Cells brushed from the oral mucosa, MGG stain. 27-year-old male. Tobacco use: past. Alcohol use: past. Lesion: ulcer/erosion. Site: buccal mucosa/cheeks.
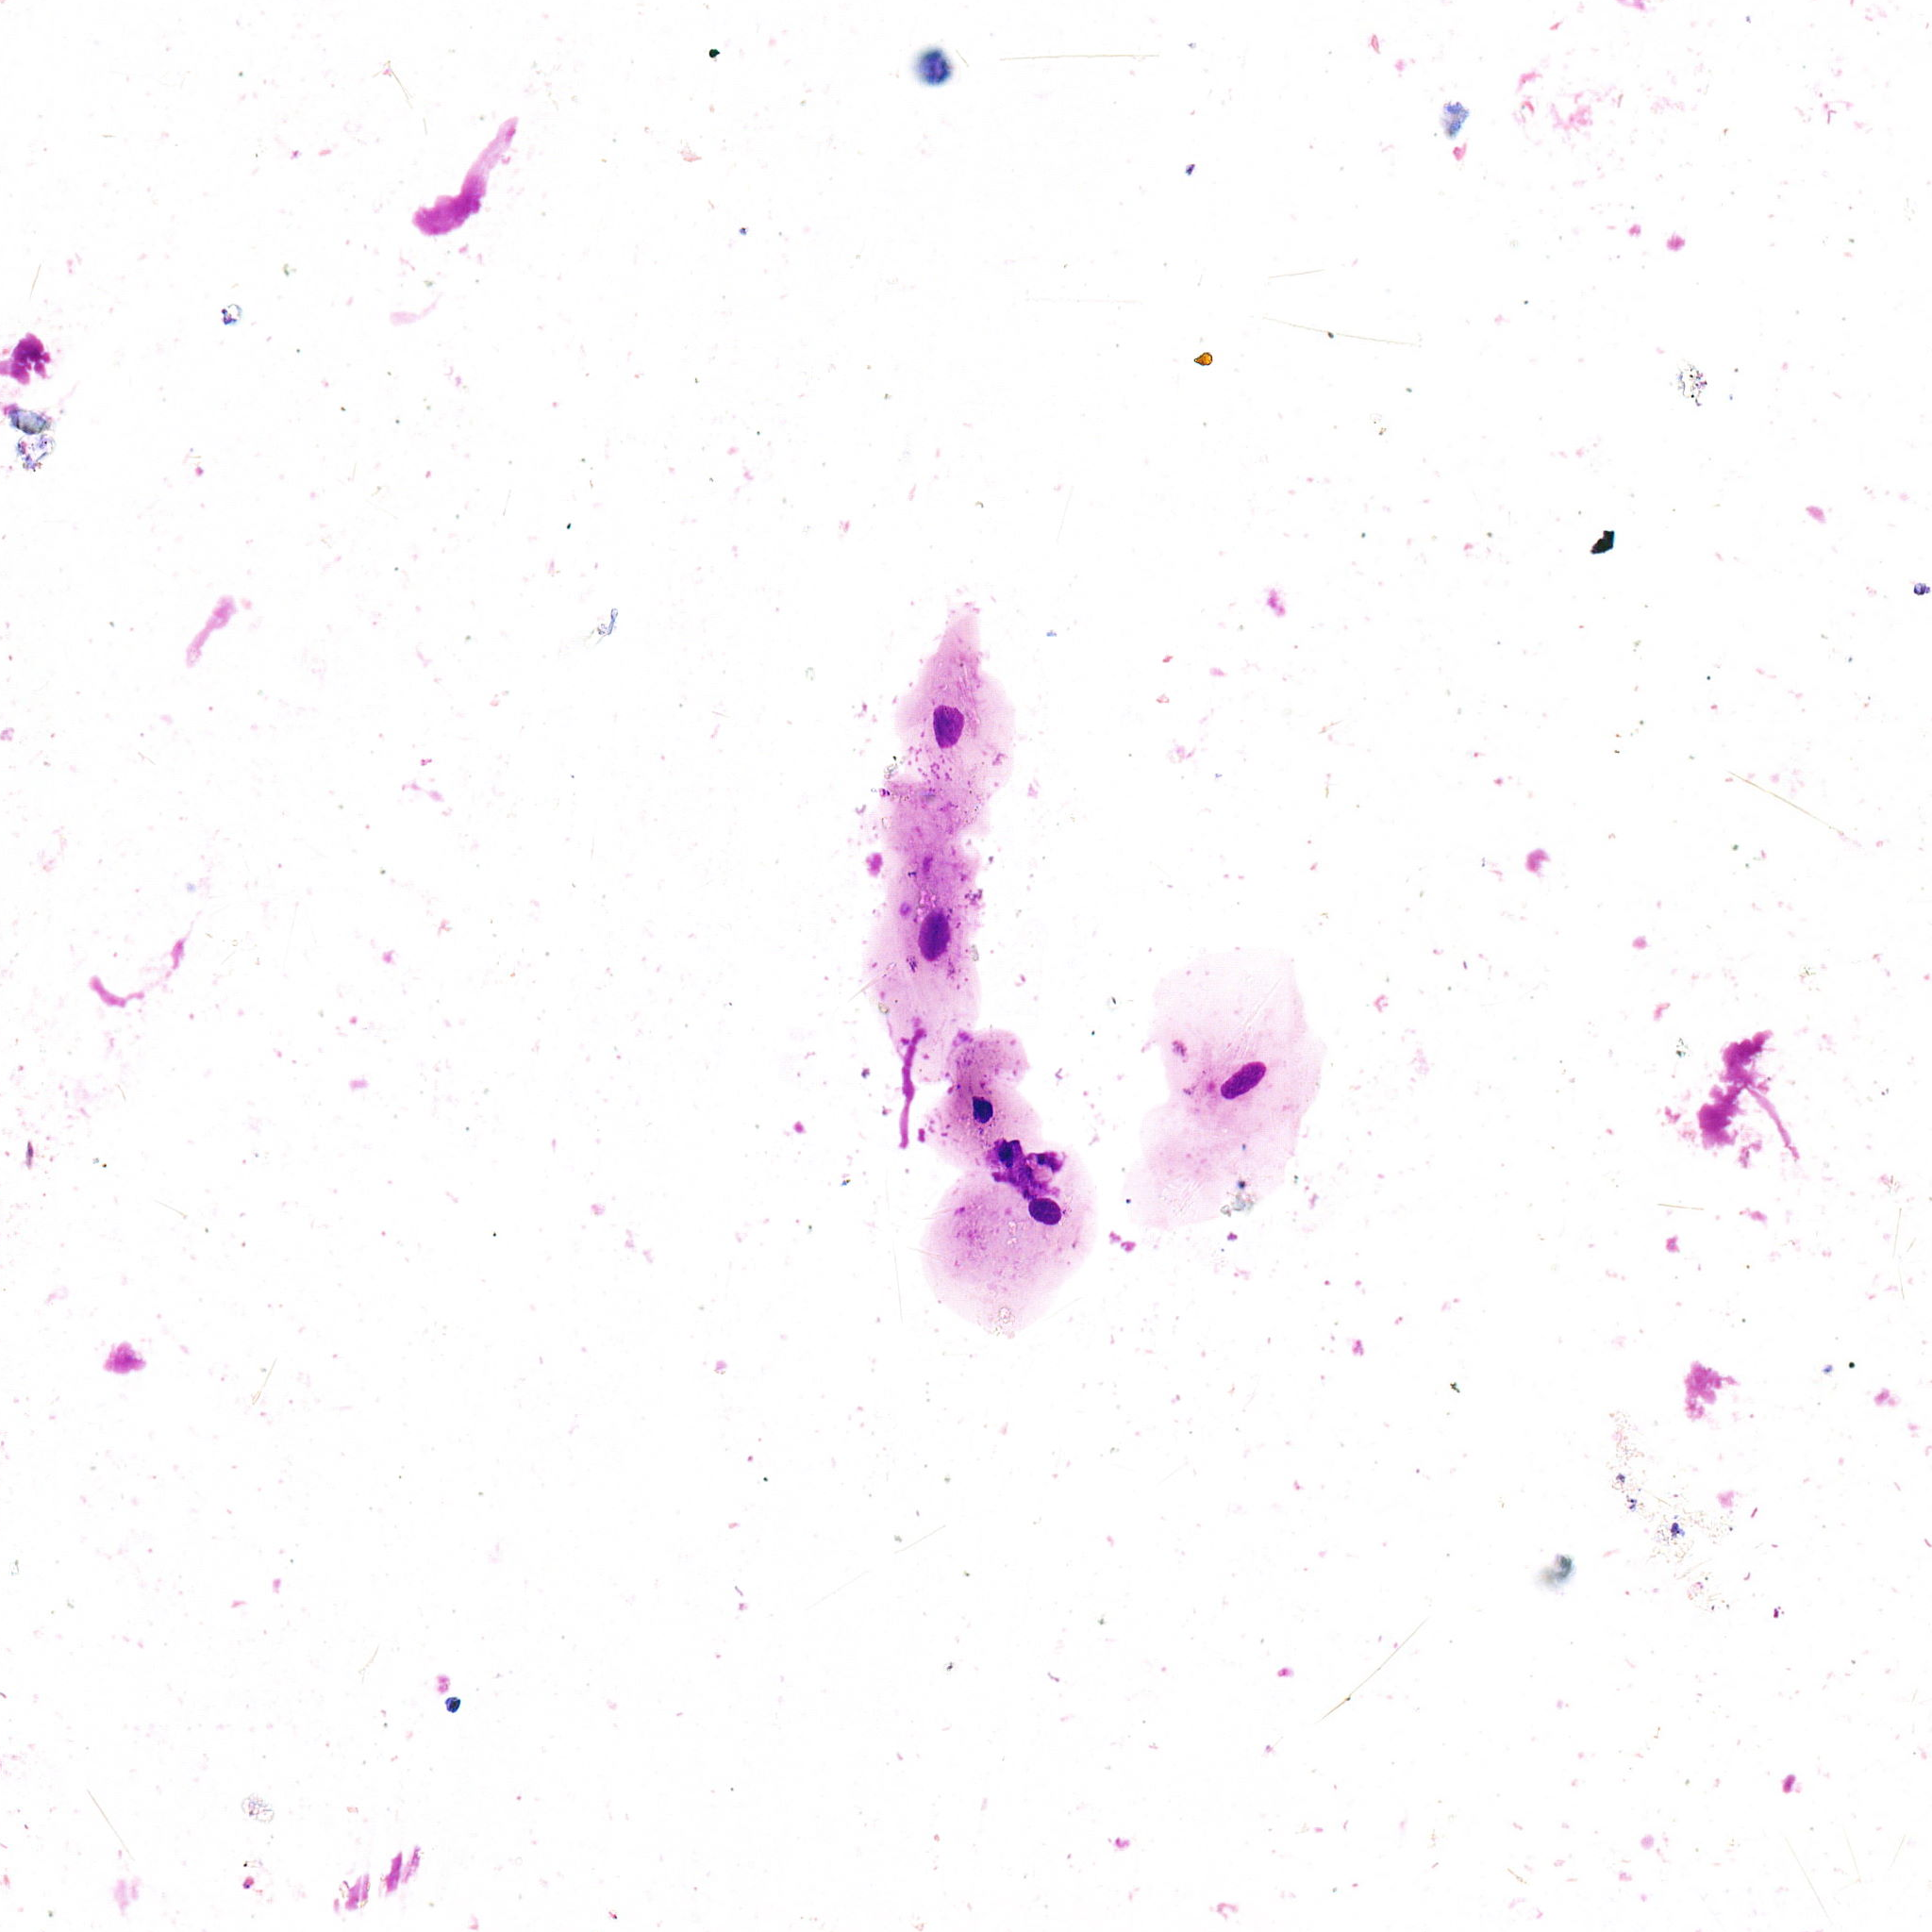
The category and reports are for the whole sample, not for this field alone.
Cytological category of the sample: I of IV, benign squamous cells without atypia.
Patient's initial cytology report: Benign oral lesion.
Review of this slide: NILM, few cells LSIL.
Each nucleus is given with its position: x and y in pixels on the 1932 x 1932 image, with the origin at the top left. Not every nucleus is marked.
Nuclei: x=949, y=727; x=935, y=935; x=1243, y=1081; x=983, y=1110; x=1045, y=1211